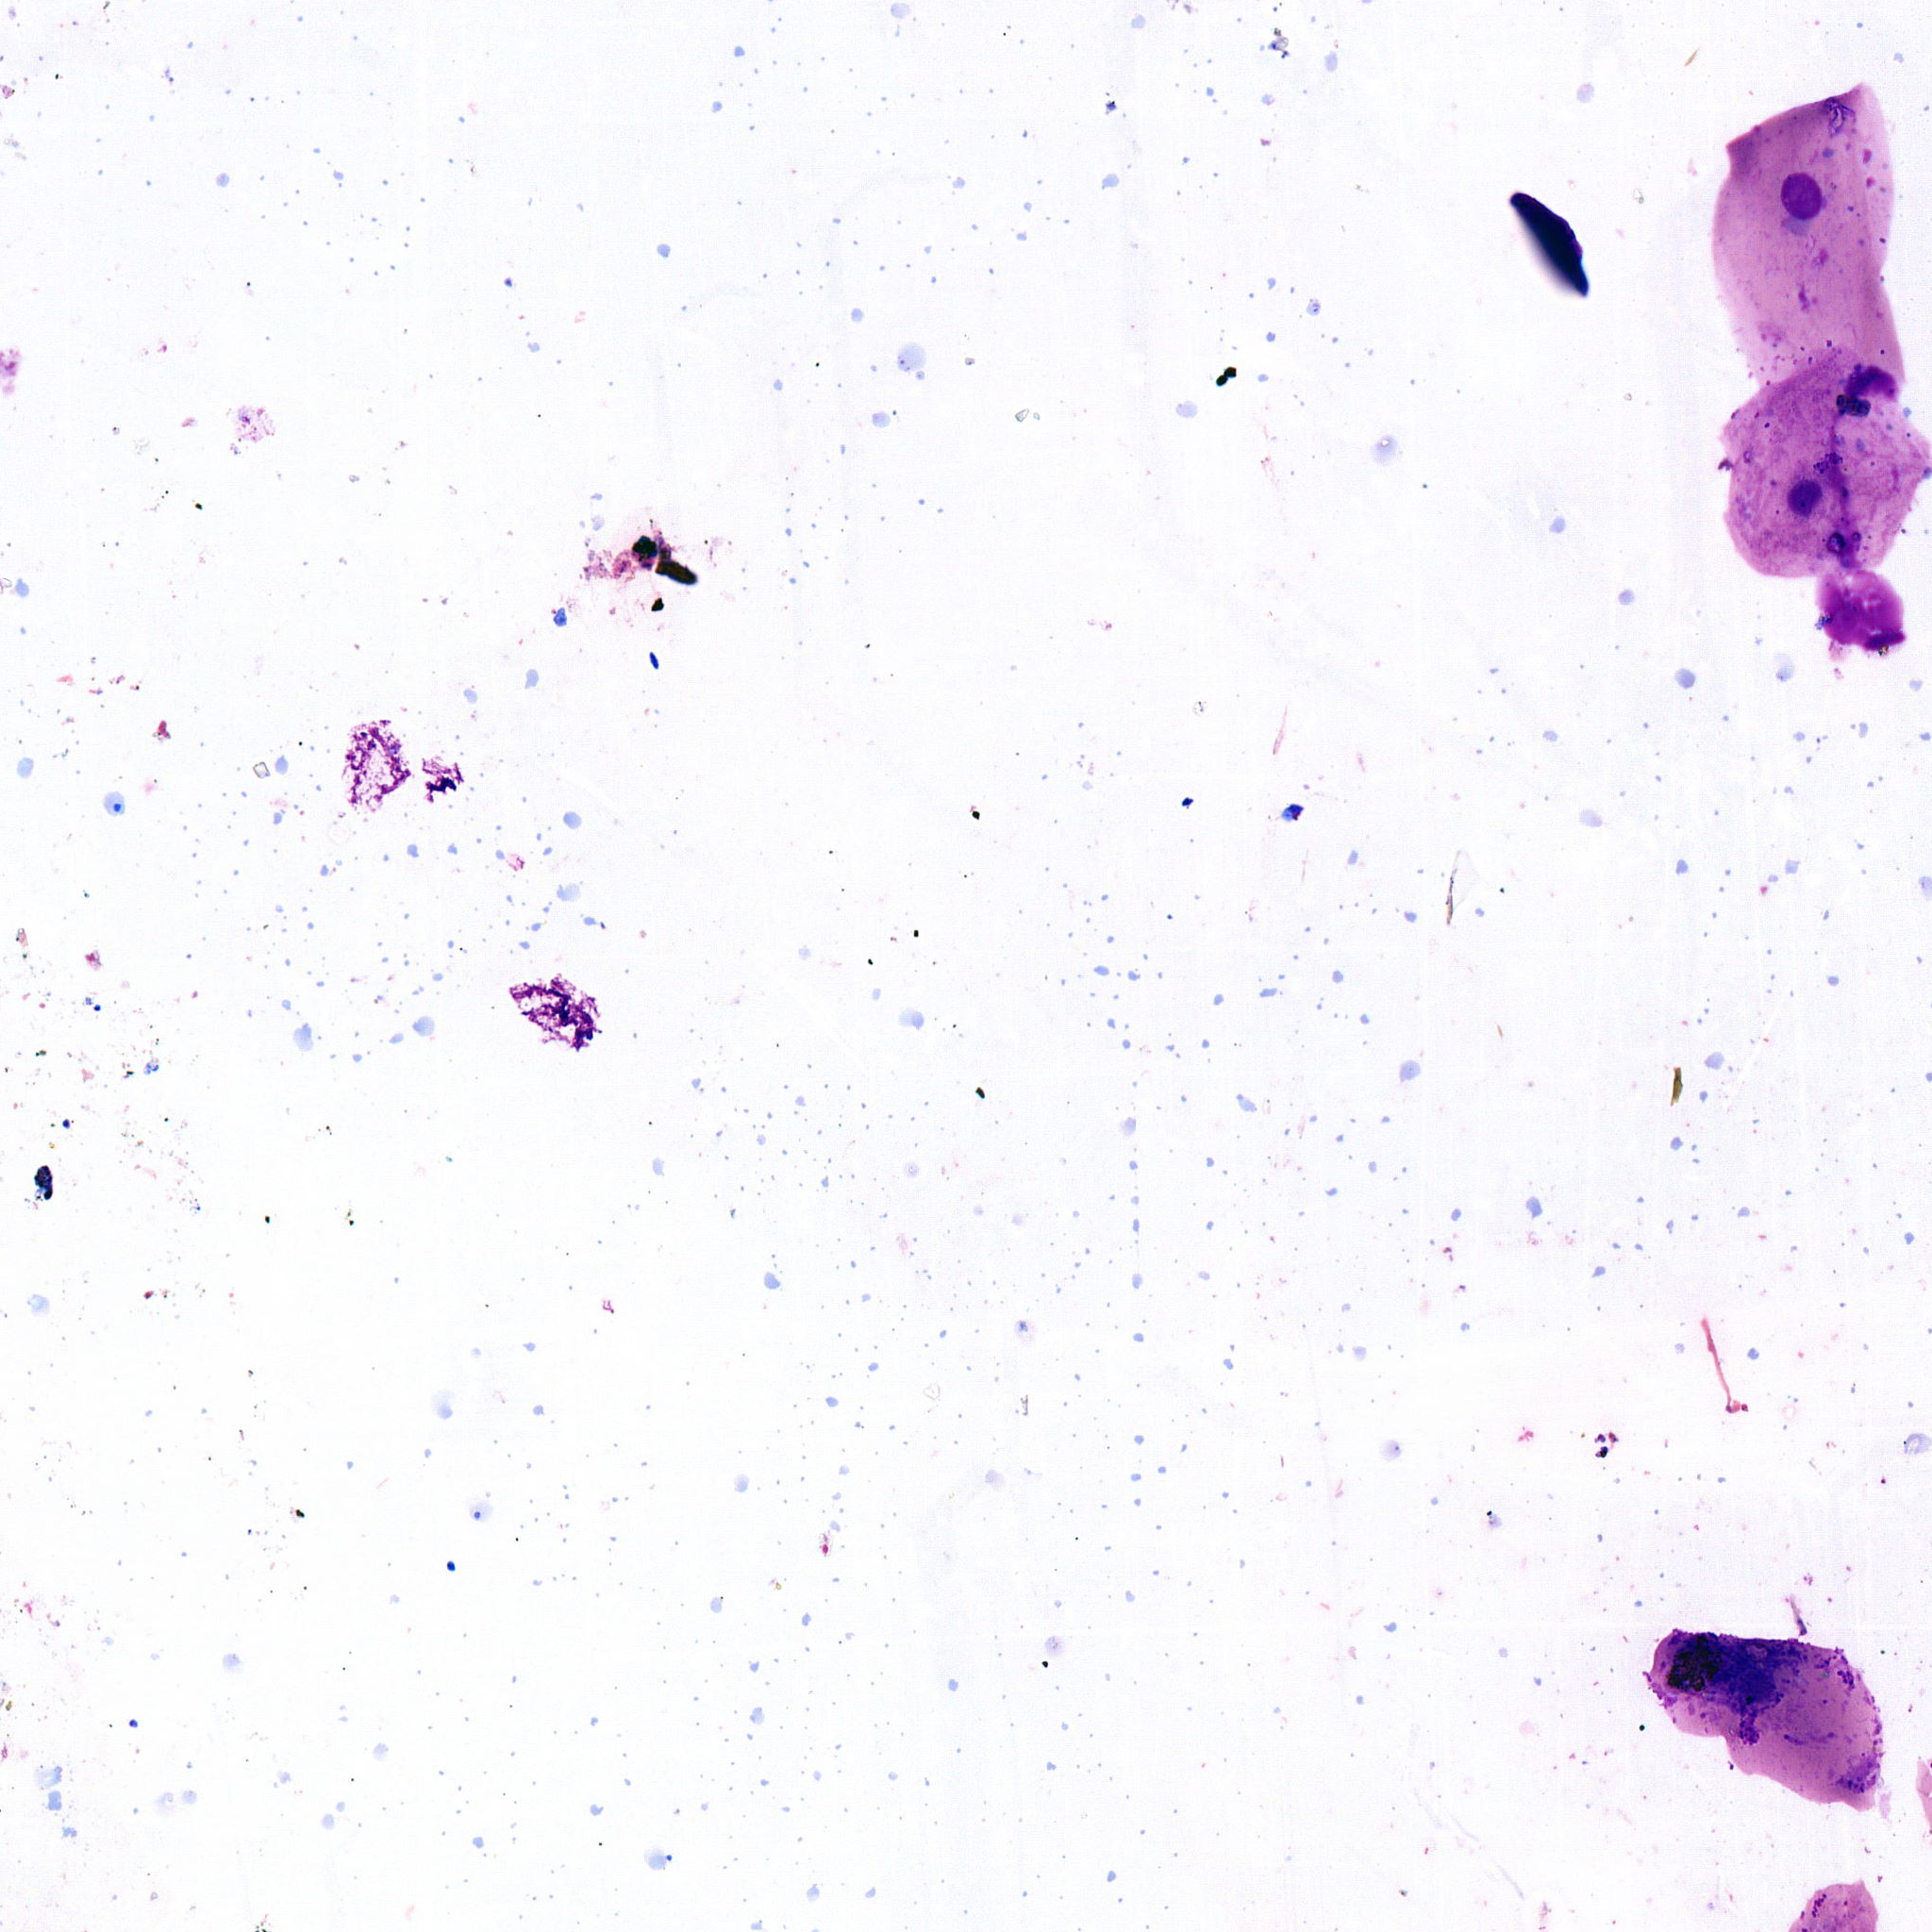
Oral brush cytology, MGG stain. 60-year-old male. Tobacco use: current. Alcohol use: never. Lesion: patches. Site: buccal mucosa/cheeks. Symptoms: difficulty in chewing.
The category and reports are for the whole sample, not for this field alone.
The sample was graded category I on a scale from I to IV: benign squamous cells without atypia.
First report, for the patient: Normal.
Second report, for this slide: NILM.
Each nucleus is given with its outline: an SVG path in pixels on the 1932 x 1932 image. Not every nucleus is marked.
Cell nucleus at d="M1782 186L1783 206L1793 218L1799 221H1810L1816 218L1821 204V188L1812 176L1805 173H1794L1786 178Z"
Cell nucleus at d="M1846 385L1850 391L1860 396L1890 401H1894L1897 398V390L1893 381L1883 371L1876 368H1868L1857 373L1848 380Z"
Cell nucleus at d="M1788 496L1790 508L1796 513L1807 517L1821 502L1824 491L1814 480L1805 479L1796 484L1790 491Z"